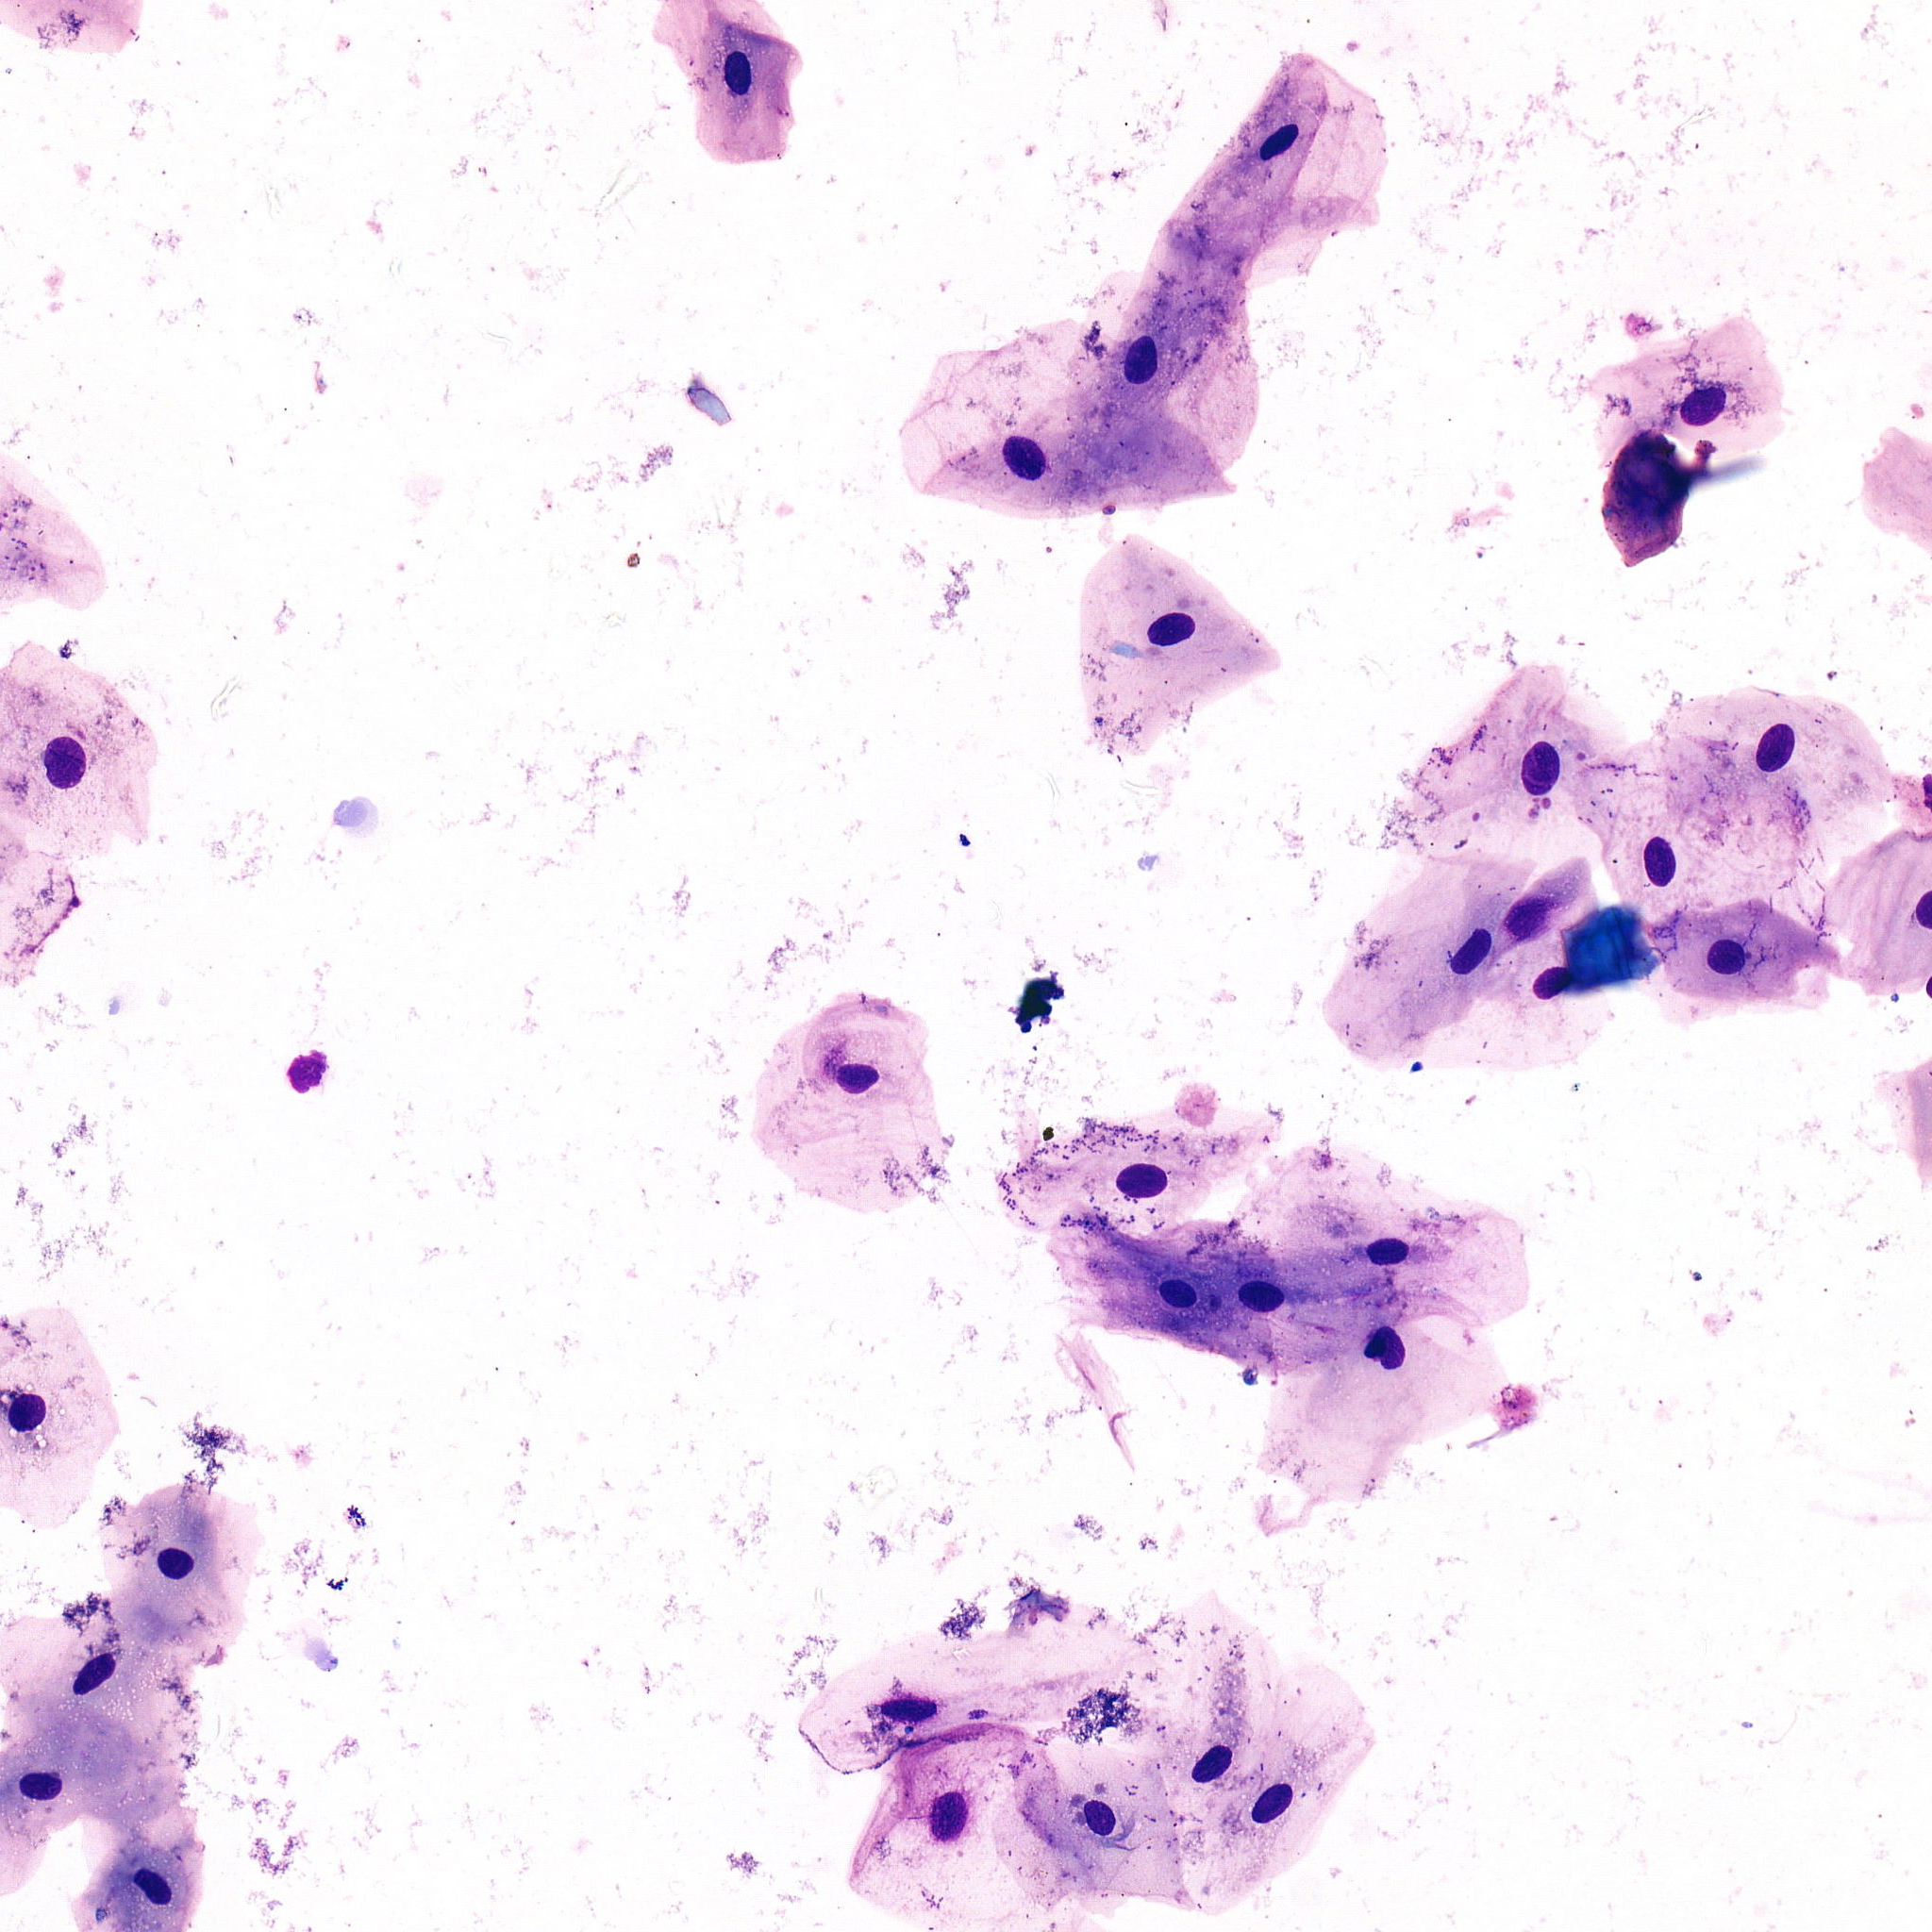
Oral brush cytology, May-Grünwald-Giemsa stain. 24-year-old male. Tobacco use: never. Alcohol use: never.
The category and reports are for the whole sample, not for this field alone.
Cytological category of the sample: I of IV, normal or benign squamous epithelial cells, no cytological atypia.
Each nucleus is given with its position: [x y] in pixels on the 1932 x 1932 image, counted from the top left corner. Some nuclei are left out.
Nuclei: [738 73]; [1279 142]; [1141 360]; [1701 406]; [1024 458]; [1171 630]; [1775 748]; [65 763]; [1541 768]; [1660 861]; [1924 910]; [1471 952]; [1726 957]; [1552 984]; [857 1081]; [1141 1181]; [1387 1252]; [1179 1293]; [1261 1297]; [1385 1348]; [27 1413]; [176 1564]; [95 1674]; [909 1709]; [1213 1763]; [41 1787]; [1273 1803]; [948 1817]; [1099 1818]; [152 1886]
Patient's initial cytology report: Normal.
Review of this slide: Normal.